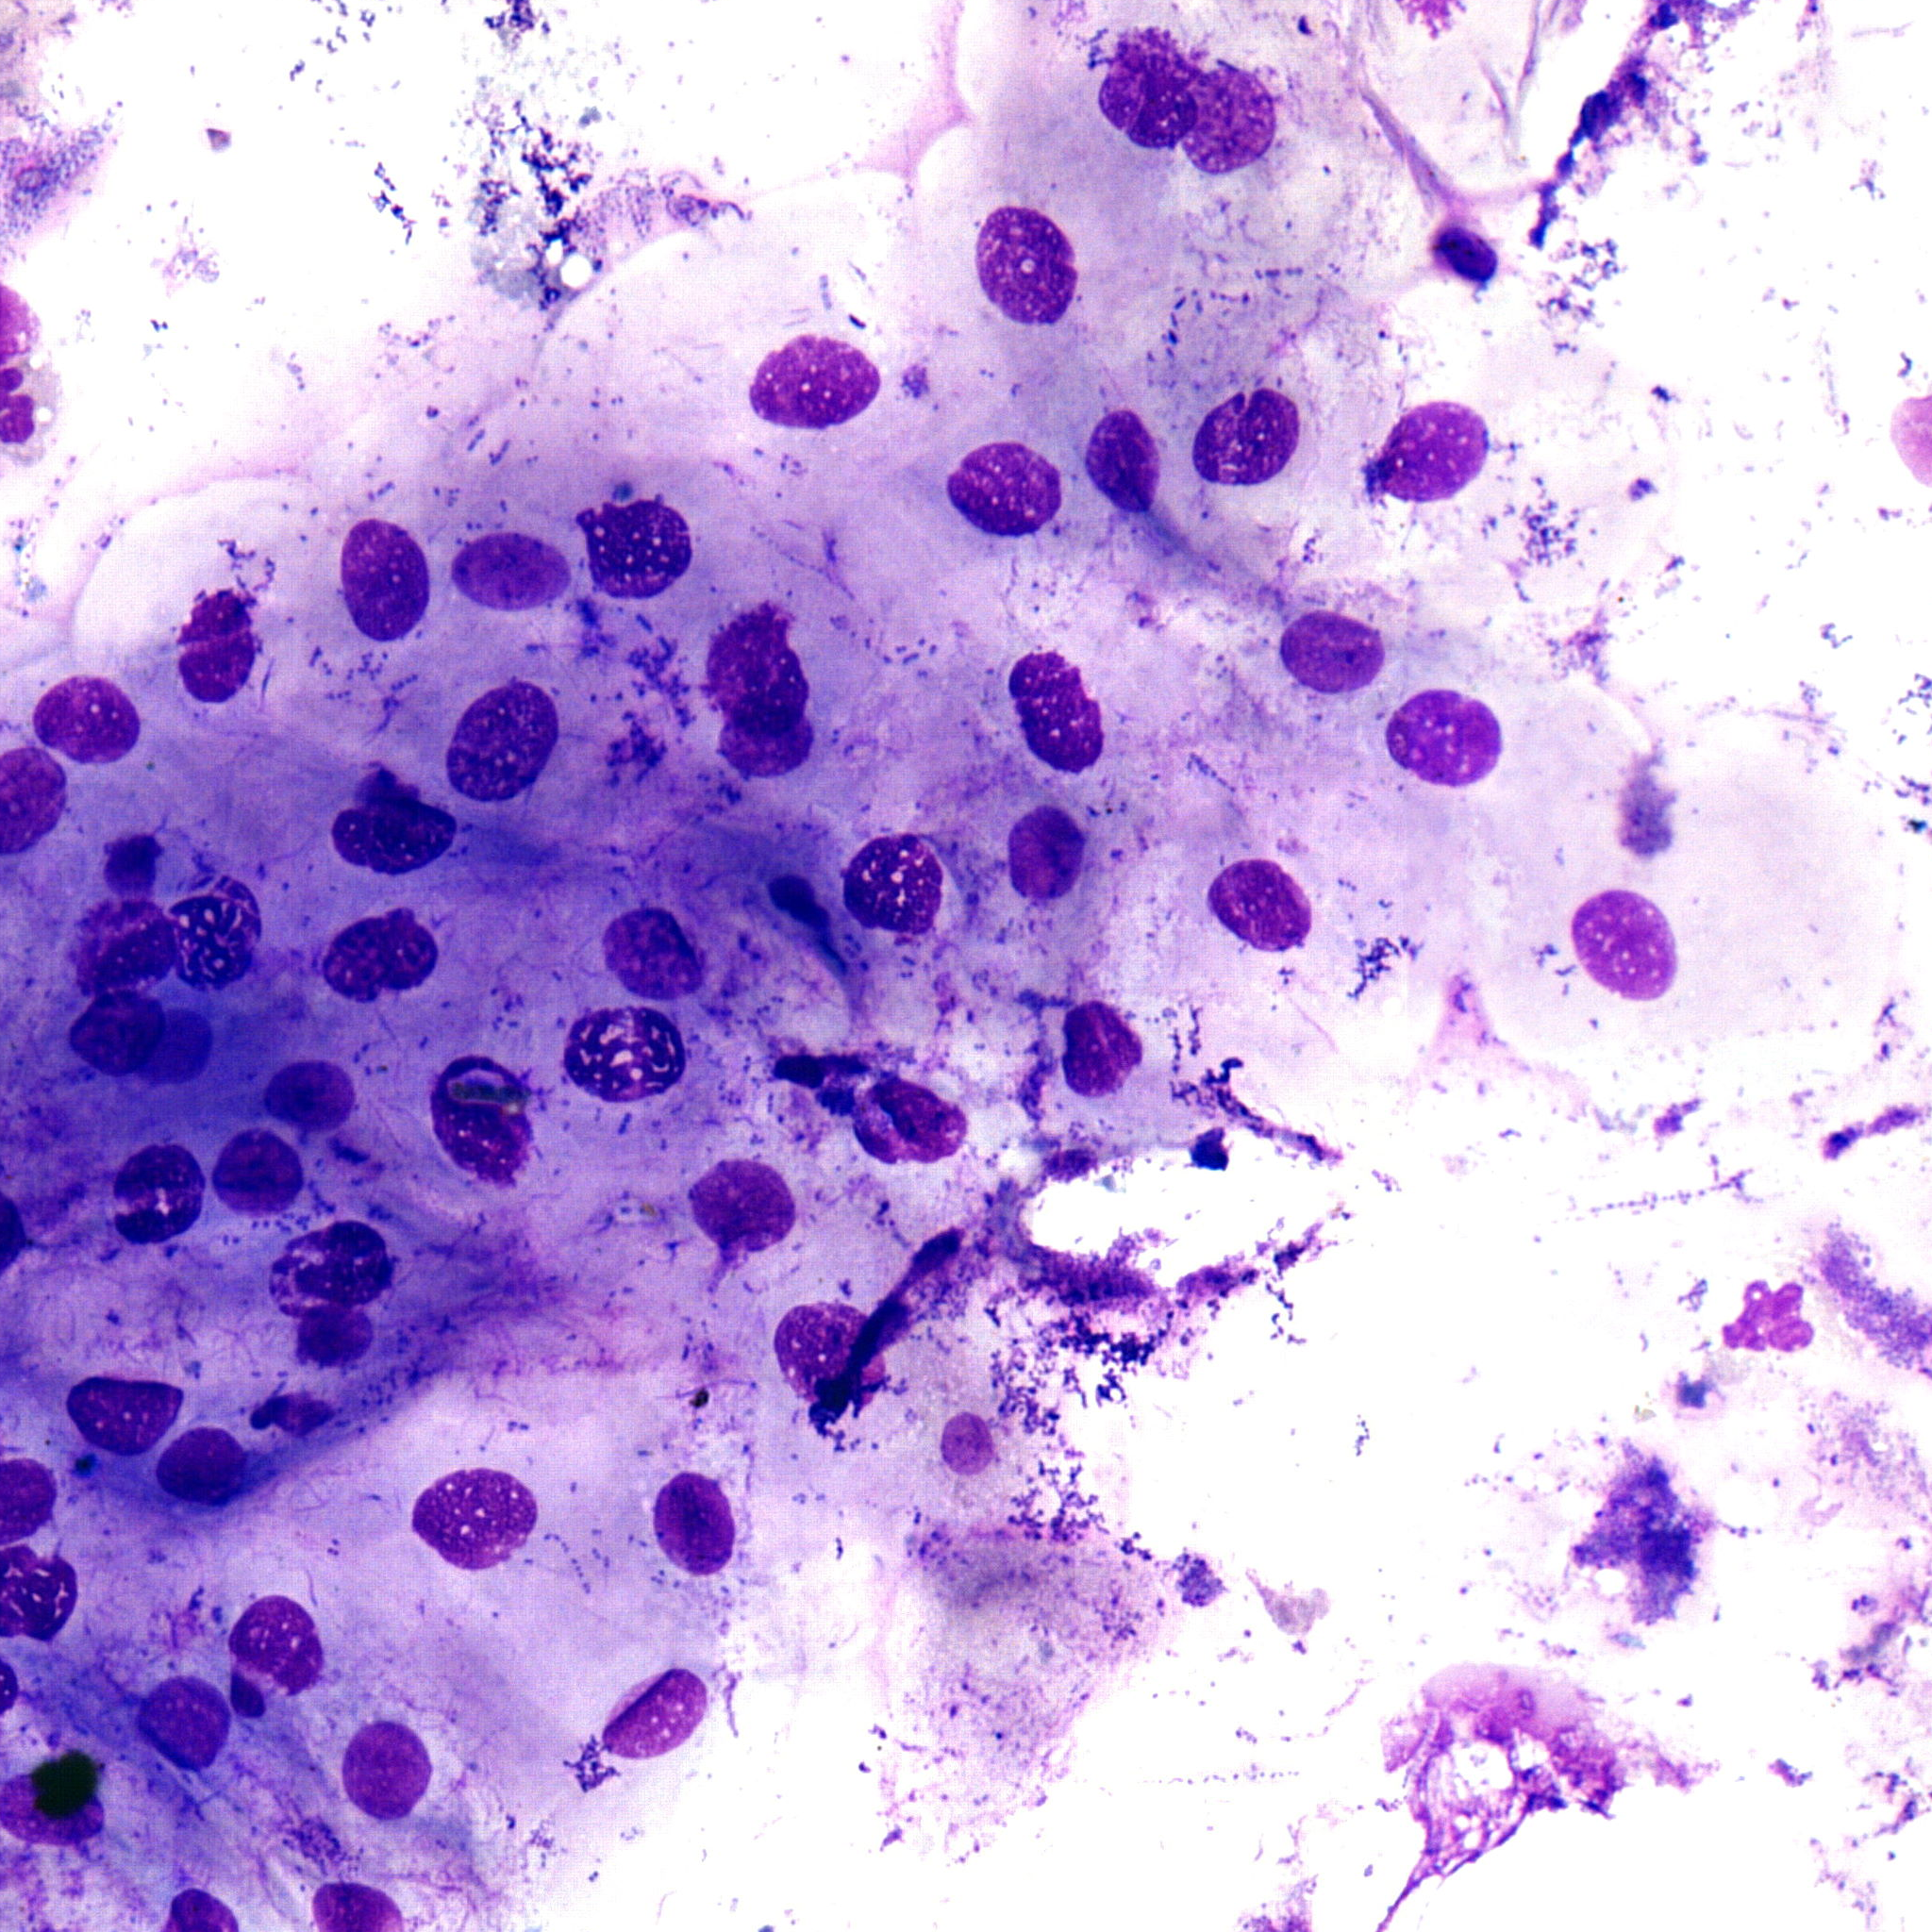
Oral exfoliative cytology (brush sample), MGG stain.
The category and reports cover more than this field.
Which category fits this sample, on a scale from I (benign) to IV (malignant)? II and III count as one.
Category II or III: changes from mild to suspicious, short of a definite malignant diagnosis.
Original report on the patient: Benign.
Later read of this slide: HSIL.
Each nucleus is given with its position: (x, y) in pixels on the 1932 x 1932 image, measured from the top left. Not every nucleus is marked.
Nuclei: (1229, 119); (1026, 264); (812, 383); (1246, 436); (1122, 460); (1004, 489); (635, 549); (510, 571); (384, 580); (217, 648); (1332, 651); (1056, 712); (86, 719); (1443, 738); (502, 741); (33, 800); (393, 819); (1046, 852); (892, 883); (1259, 905); (124, 945); (652, 953); (380, 955); (116, 1032); (180, 1045); (1102, 1048); (624, 1054); (309, 1096); (909, 1119); (481, 1120); (258, 1172); (159, 1193); (741, 1212); (330, 1267); (334, 1334); (292, 1414); (124, 1416); (201, 1466); (28, 1502); (475, 1519); (694, 1524); (275, 1645); (9, 1686); (183, 1723); (386, 1770); (358, 1907); (200, 1909)